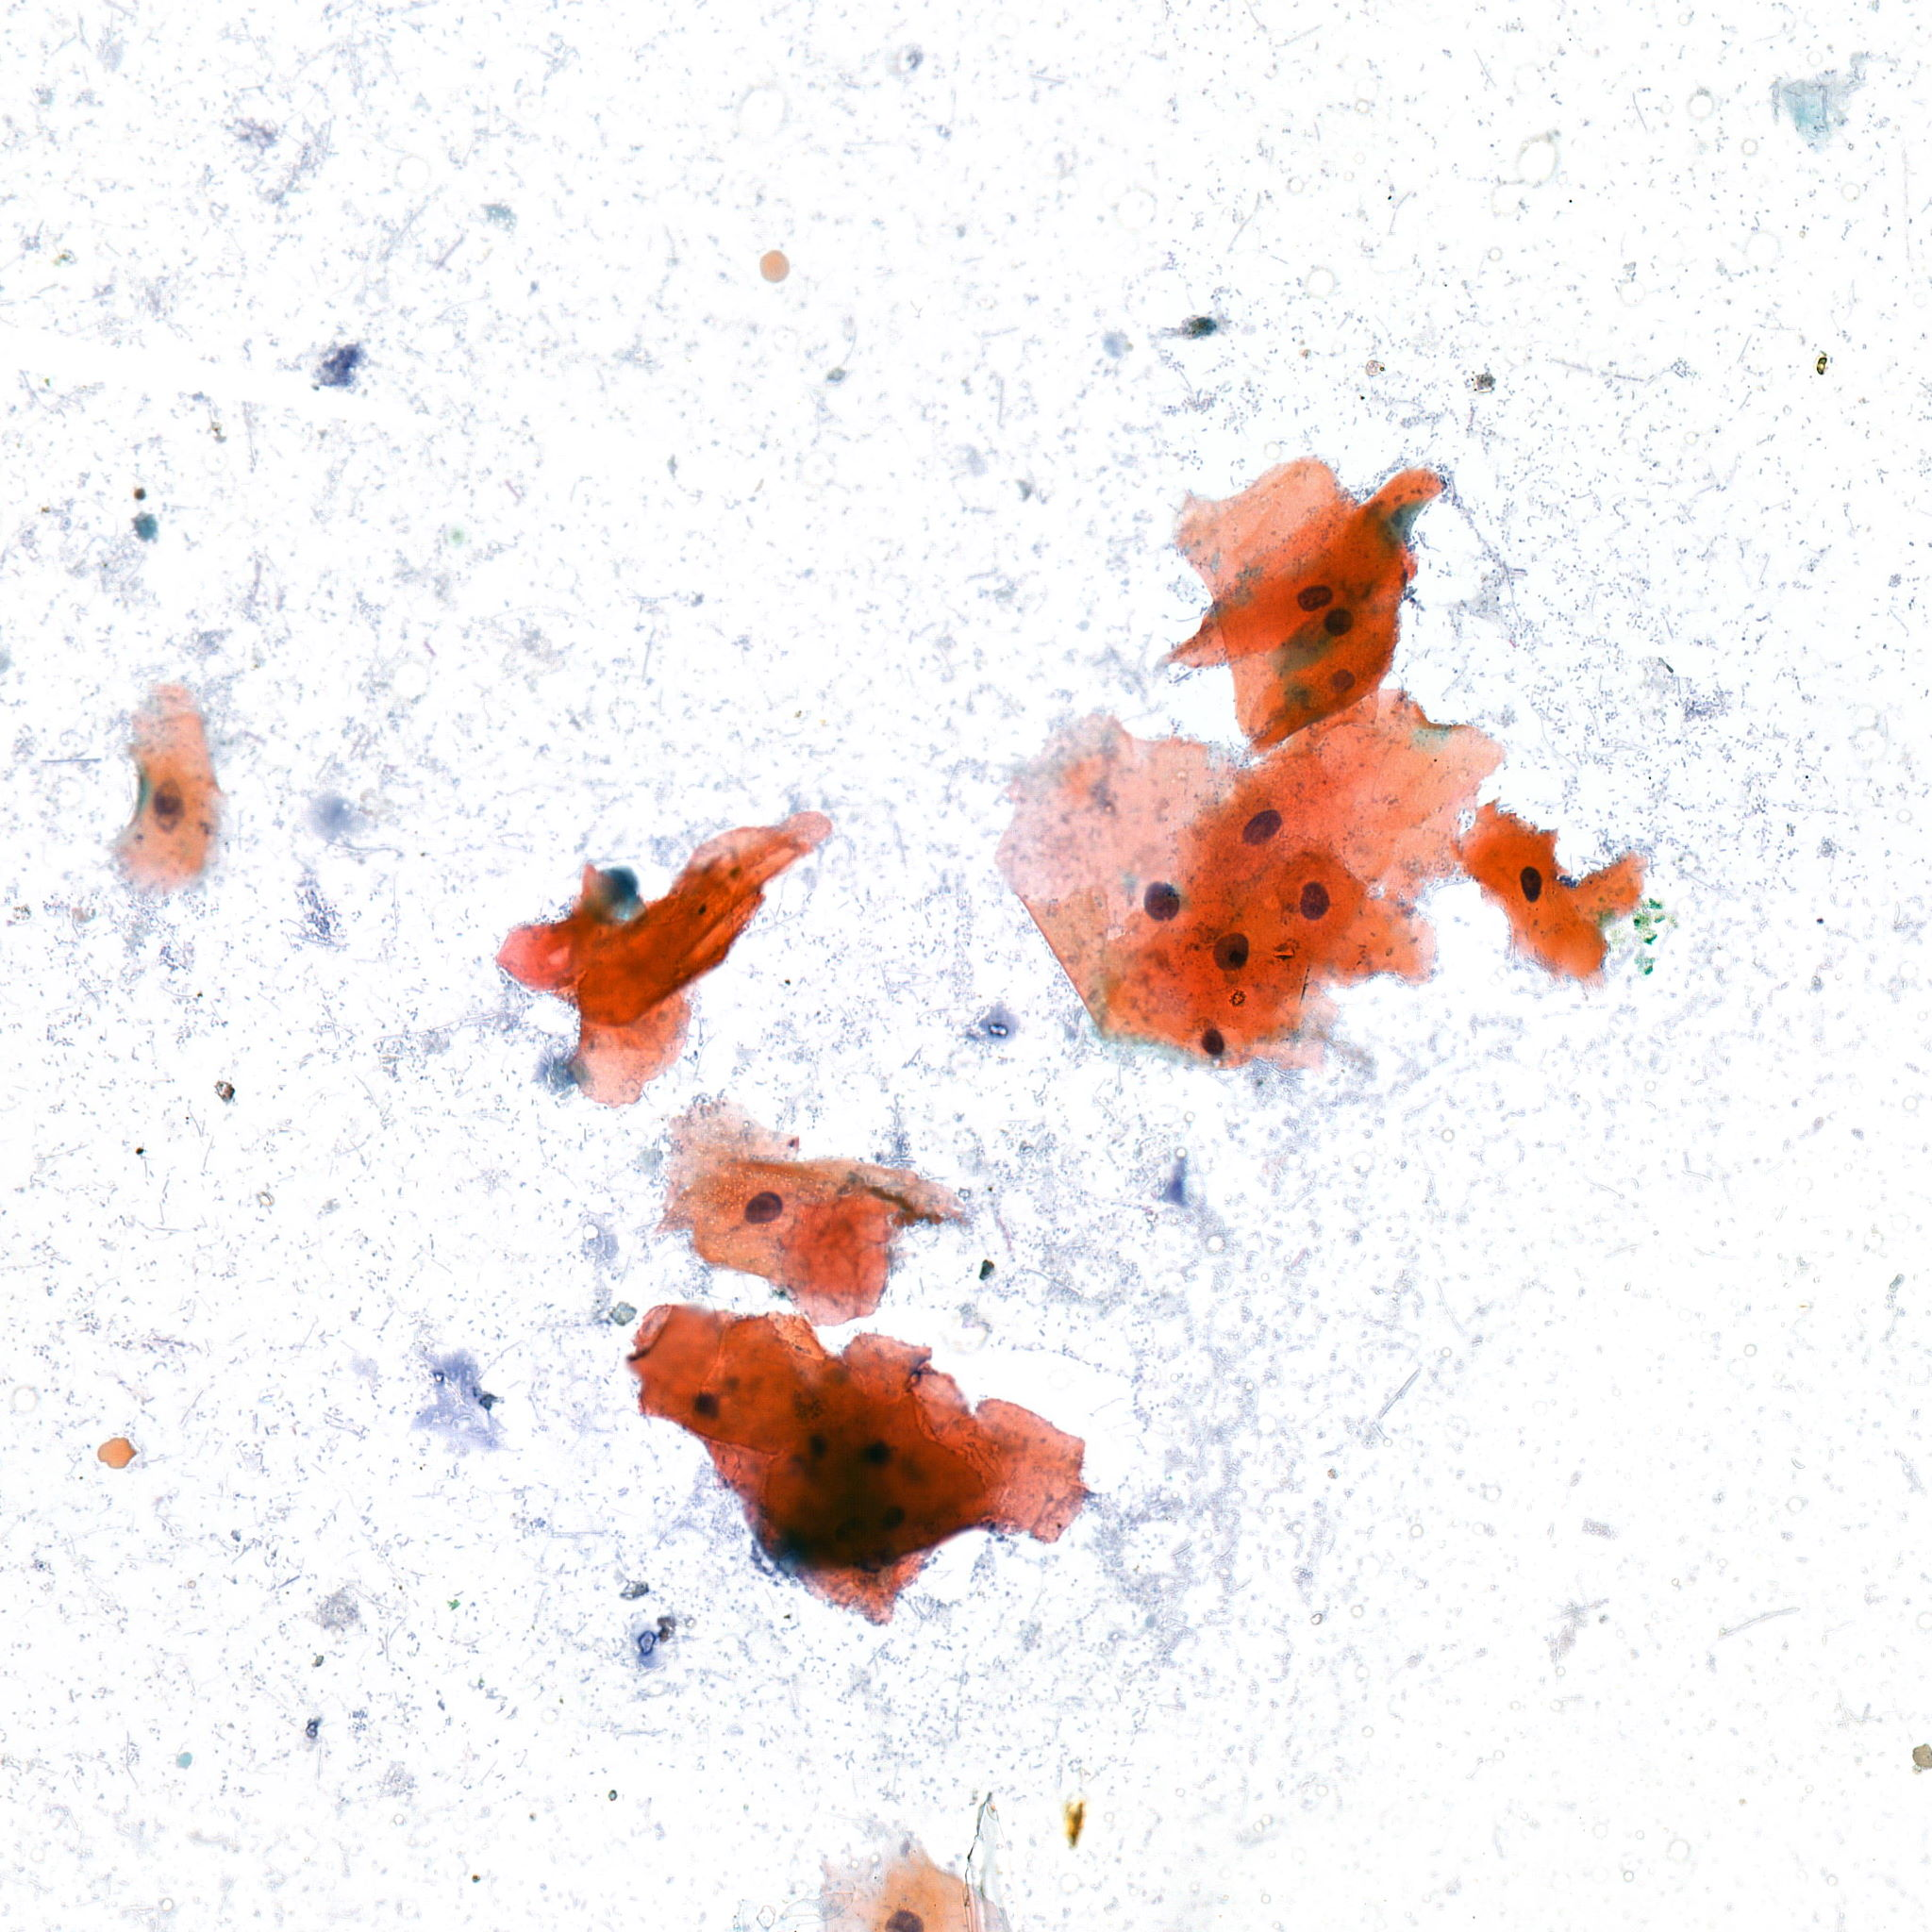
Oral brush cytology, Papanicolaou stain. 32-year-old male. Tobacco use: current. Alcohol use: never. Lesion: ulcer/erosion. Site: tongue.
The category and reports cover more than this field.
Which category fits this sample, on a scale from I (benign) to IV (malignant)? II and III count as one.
Category I: benign squamous cells without atypia.
First report, for the patient: Normal.
Second report, for this slide: NILM.
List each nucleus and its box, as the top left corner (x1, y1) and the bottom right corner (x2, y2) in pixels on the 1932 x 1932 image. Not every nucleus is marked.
Nuclei: x1=1296, y1=584, x2=1333, y2=611; x1=1324, y1=608, x2=1354, y2=636; x1=154, y1=778, x2=182, y2=831; x1=1242, y1=808, x2=1284, y2=846; x1=1521, y1=866, x2=1542, y2=903; x1=1300, y1=881, x2=1328, y2=921; x1=1144, y1=882, x2=1180, y2=921; x1=1215, y1=933, x2=1248, y2=969; x1=1203, y1=1029, x2=1223, y2=1056; x1=744, y1=1192, x2=782, y2=1223; x1=694, y1=1393, x2=718, y2=1419; x1=809, y1=1436, x2=824, y2=1456; x1=882, y1=1507, x2=904, y2=1527